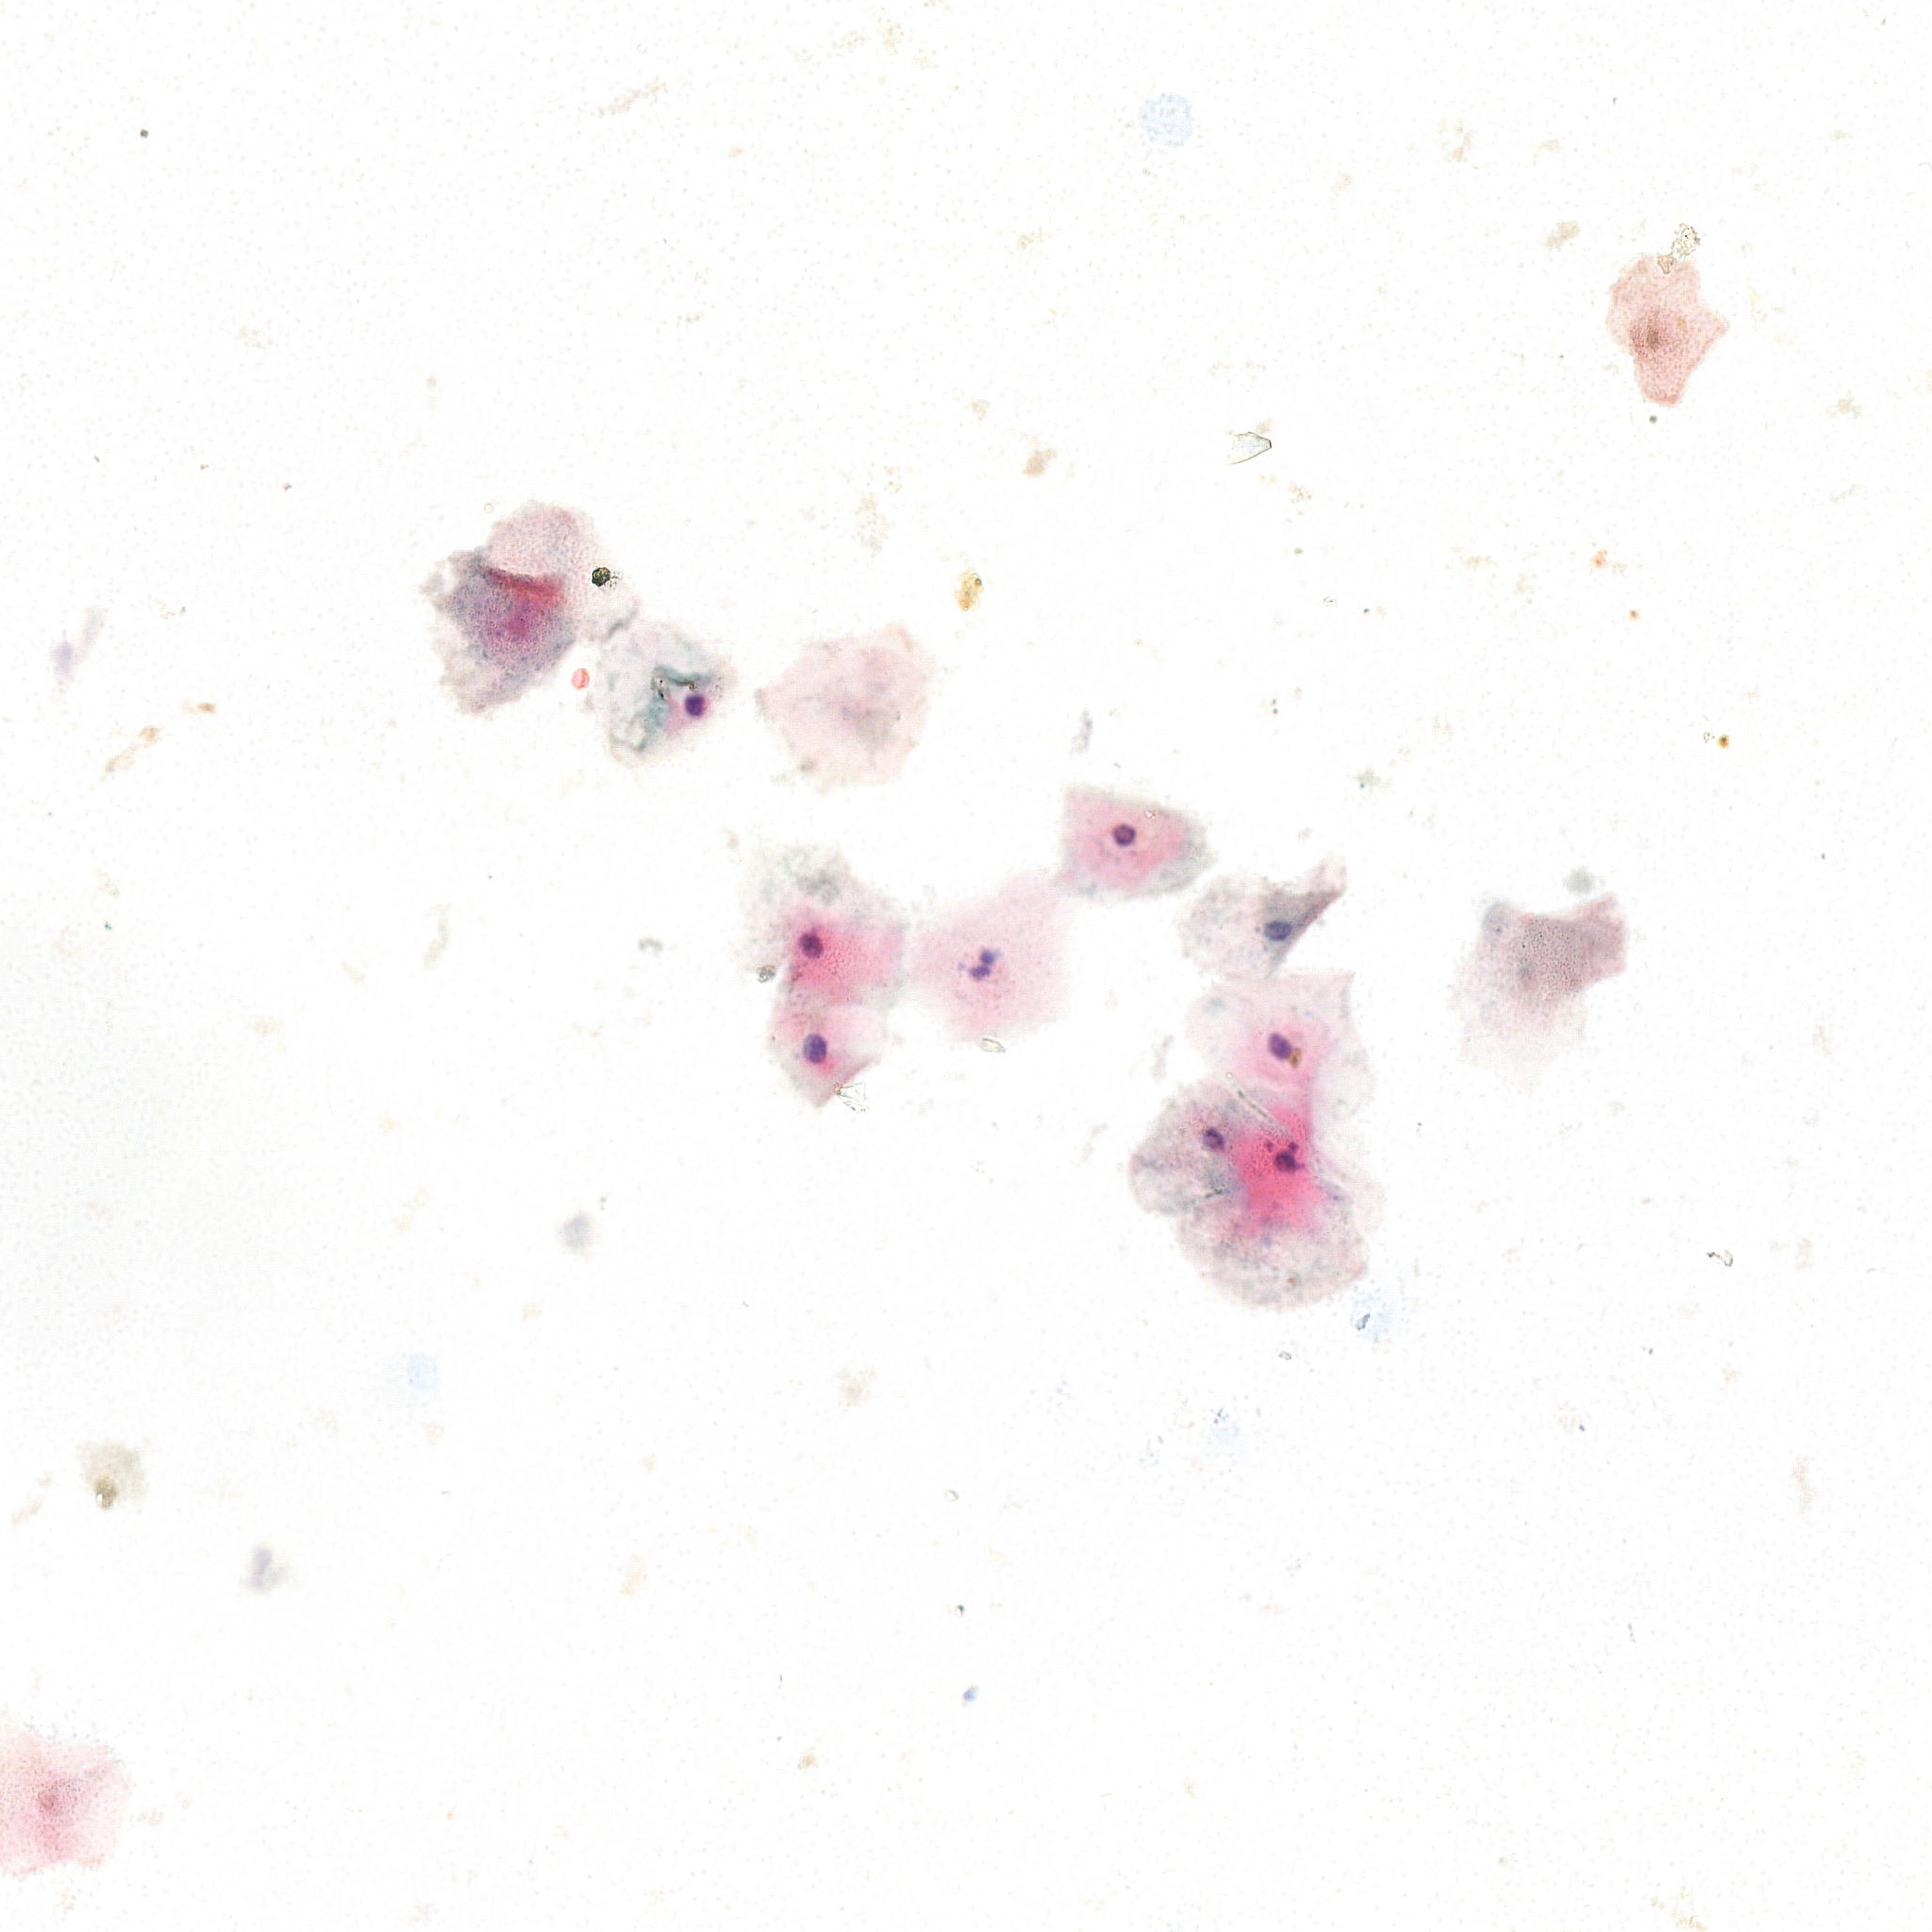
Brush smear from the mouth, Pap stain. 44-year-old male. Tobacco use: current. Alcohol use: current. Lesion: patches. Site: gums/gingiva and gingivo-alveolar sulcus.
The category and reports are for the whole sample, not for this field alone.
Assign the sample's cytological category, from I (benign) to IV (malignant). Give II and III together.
Category I: normal or benign squamous epithelial cells, no cytological atypia.
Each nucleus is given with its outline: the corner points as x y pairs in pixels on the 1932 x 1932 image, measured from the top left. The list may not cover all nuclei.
- [686 701 686 710 689 715 701 715 706 709 706 699 701 694 691 695]: nucleus
- [1110 830 1110 837 1118 846 1128 847 1135 842 1137 833 1134 826 1118 823]: nucleus
- [1264 924 1265 933 1272 939 1284 941 1291 934 1291 926 1288 921 1268 921]: nucleus
- [798 938 798 943 802 947 803 955 807 958 817 958 823 955 825 946 824 938 813 933 804 933]: nucleus
- [1267 1037 1268 1051 1275 1056 1277 1060 1285 1060 1292 1047 1290 1040 1285 1035 1279 1033 1273 1033]: nucleus
- [804 1039 805 1057 815 1064 823 1062 827 1056 828 1048 828 1041 825 1036 821 1032 810 1032]: nucleus
- [1205 1132 1206 1143 1213 1151 1222 1151 1224 1147 1223 1134 1214 1127 1207 1127]: nucleus
- [1275 1155 1275 1165 1281 1171 1291 1173 1297 1169 1297 1161 1292 1152 1280 1150]: nucleus
First report, for the patient: Absence of atypical or abnormal cells.
Second report, for this slide: Normal.